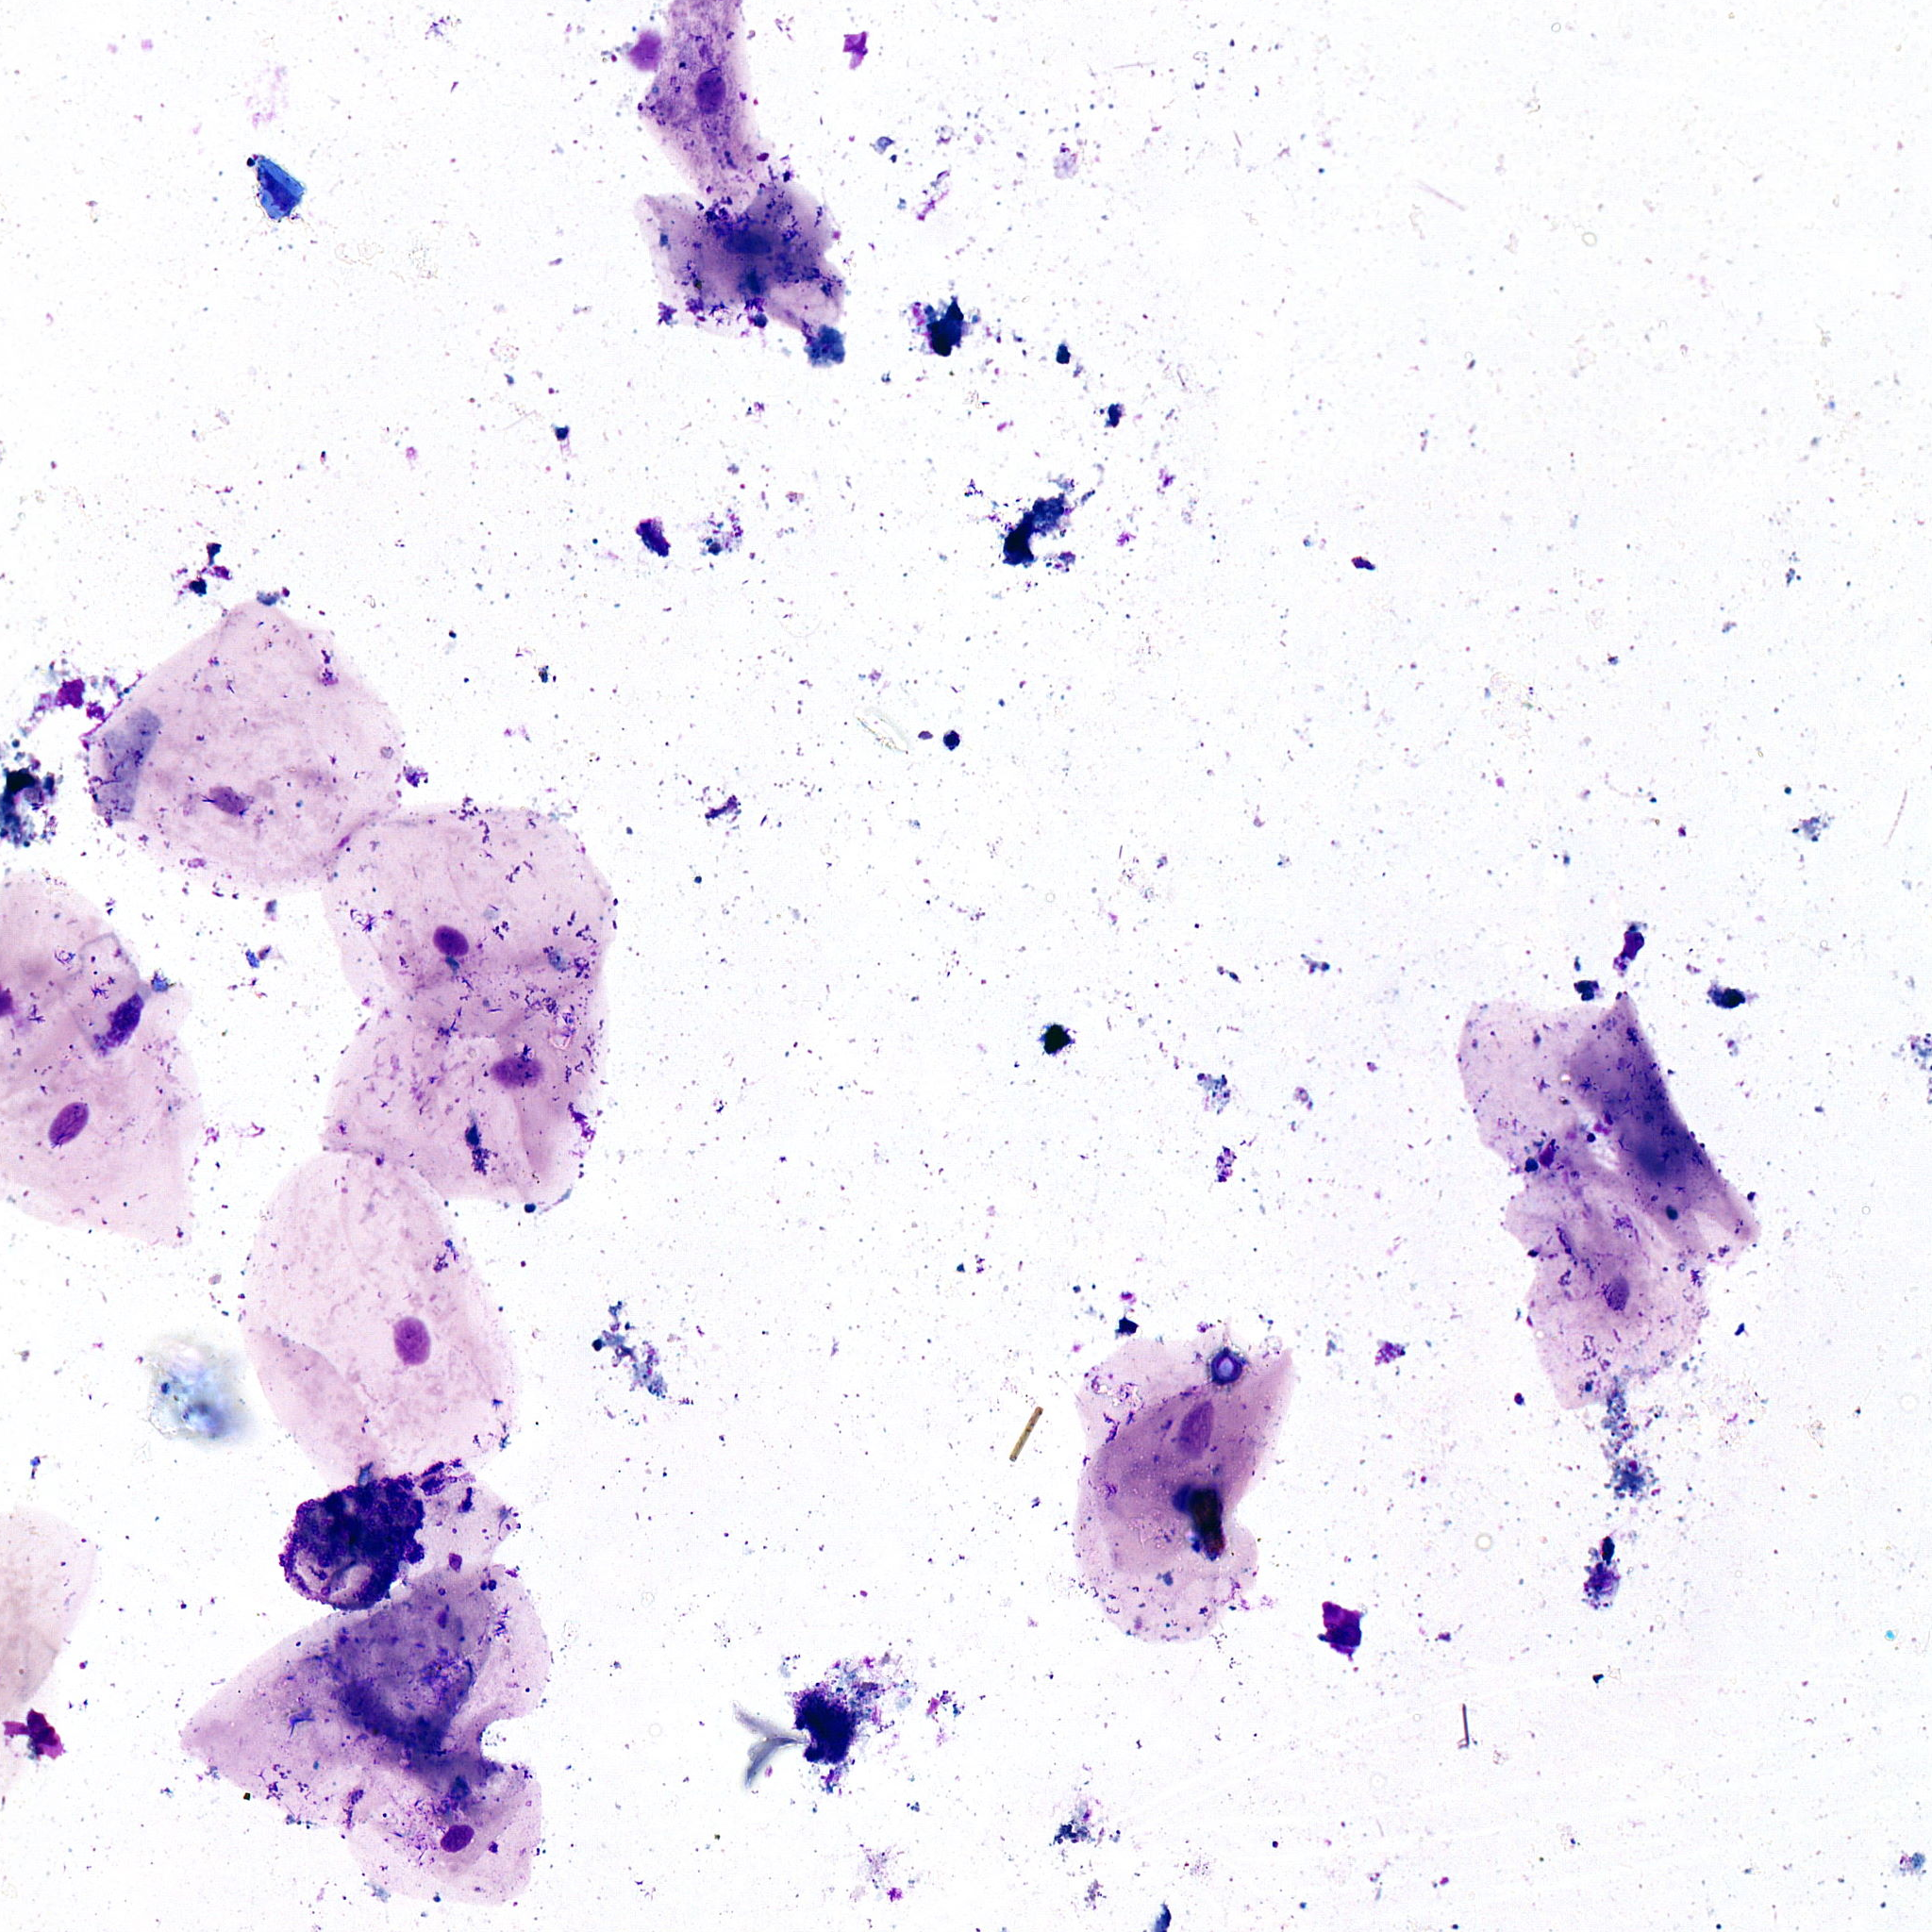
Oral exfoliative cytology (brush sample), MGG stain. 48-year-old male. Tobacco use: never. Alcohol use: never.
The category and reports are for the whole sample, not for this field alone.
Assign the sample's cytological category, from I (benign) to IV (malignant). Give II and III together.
Category I: benign squamous cells without atypia.
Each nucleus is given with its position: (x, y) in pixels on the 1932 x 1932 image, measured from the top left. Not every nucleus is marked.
Nuclei: (710, 94); (746, 244); (228, 802); (450, 941); (518, 1074); (69, 1124); (1615, 1294); (412, 1340); (1196, 1429); (458, 1838)
First report, for the patient: Normal.
Second report, for this slide: NILM.